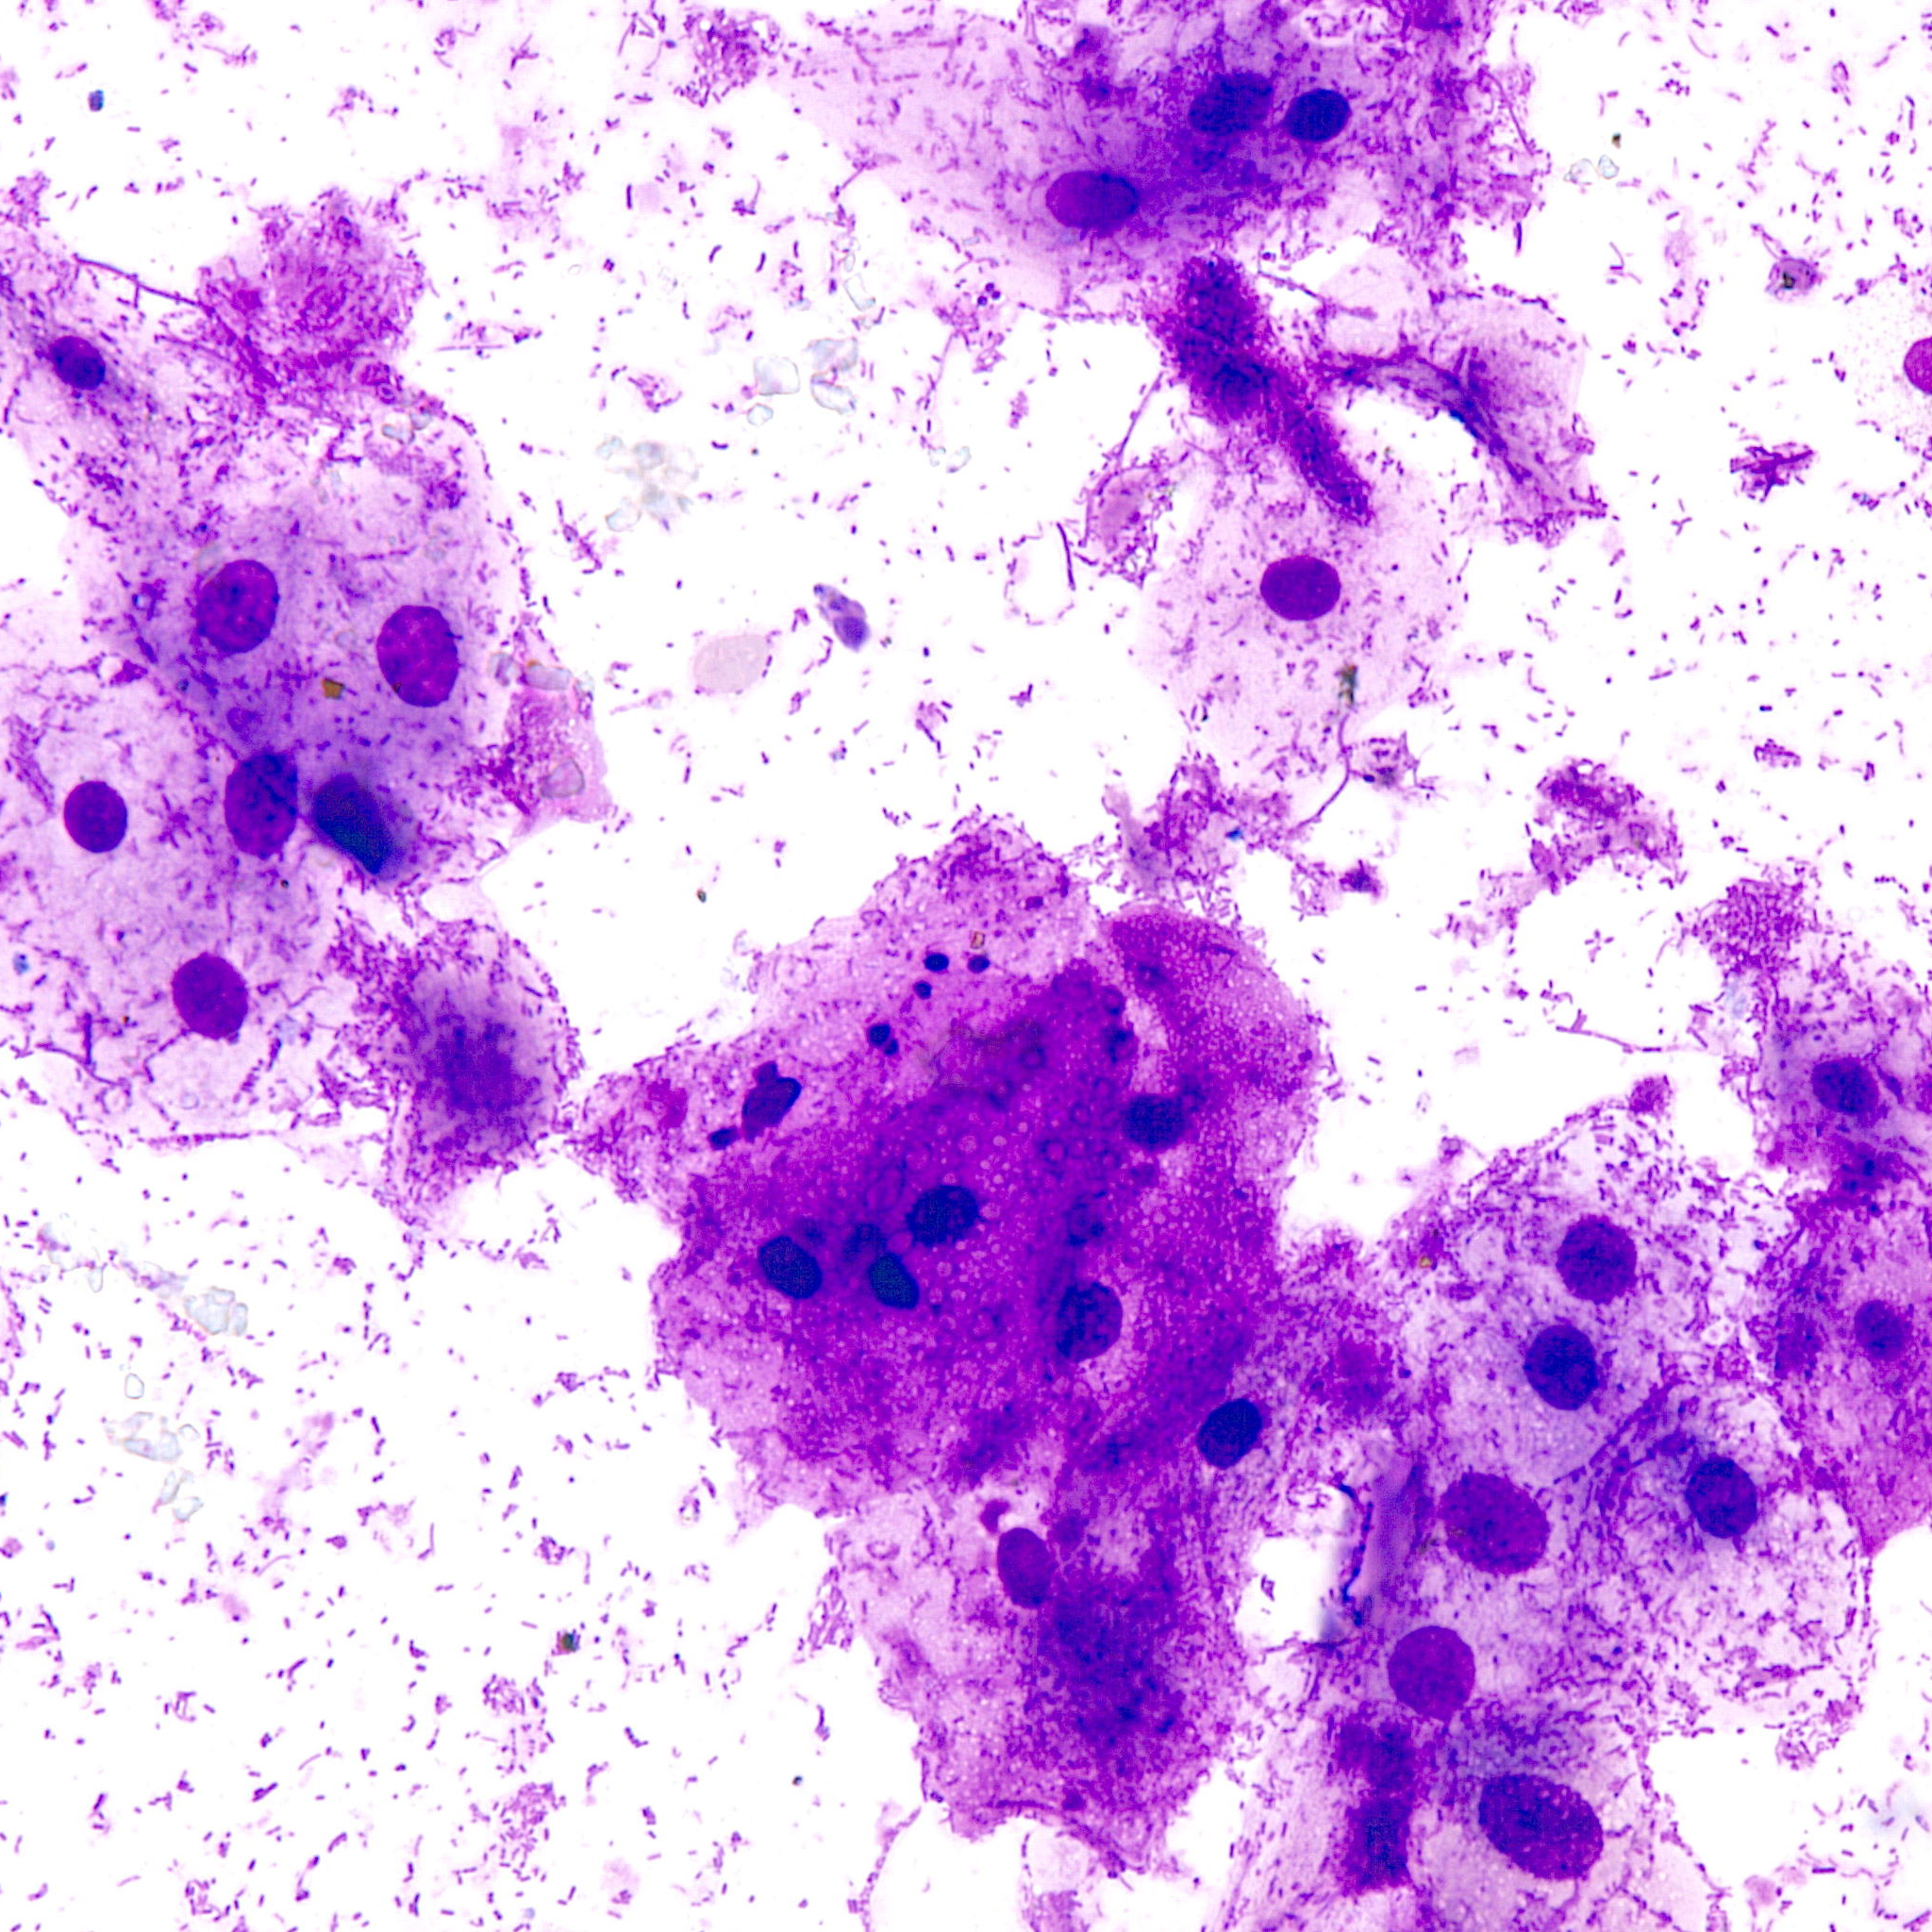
Oral exfoliative cytology (brush sample), MGG stain.
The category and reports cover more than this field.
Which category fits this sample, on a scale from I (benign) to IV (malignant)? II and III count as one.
Category II or III: mild changes up to atypical or suspicious cells, not definitely malignant.
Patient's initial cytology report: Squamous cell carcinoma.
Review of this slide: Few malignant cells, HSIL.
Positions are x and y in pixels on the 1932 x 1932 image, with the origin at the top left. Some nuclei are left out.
Nuclei: x=1230, y=104; x=1317, y=116; x=1093, y=200; x=78, y=364; x=1919, y=366; x=1301, y=588; x=238, y=608; x=417, y=656; x=261, y=803; x=95, y=816; x=209, y=996; x=1845, y=1086; x=1157, y=1123; x=943, y=1216; x=1597, y=1257; x=791, y=1269; x=893, y=1282; x=1088, y=1321; x=1884, y=1332; x=1562, y=1367; x=1229, y=1433; x=1723, y=1496; x=1495, y=1522; x=1024, y=1567; x=1432, y=1673; x=1541, y=1827